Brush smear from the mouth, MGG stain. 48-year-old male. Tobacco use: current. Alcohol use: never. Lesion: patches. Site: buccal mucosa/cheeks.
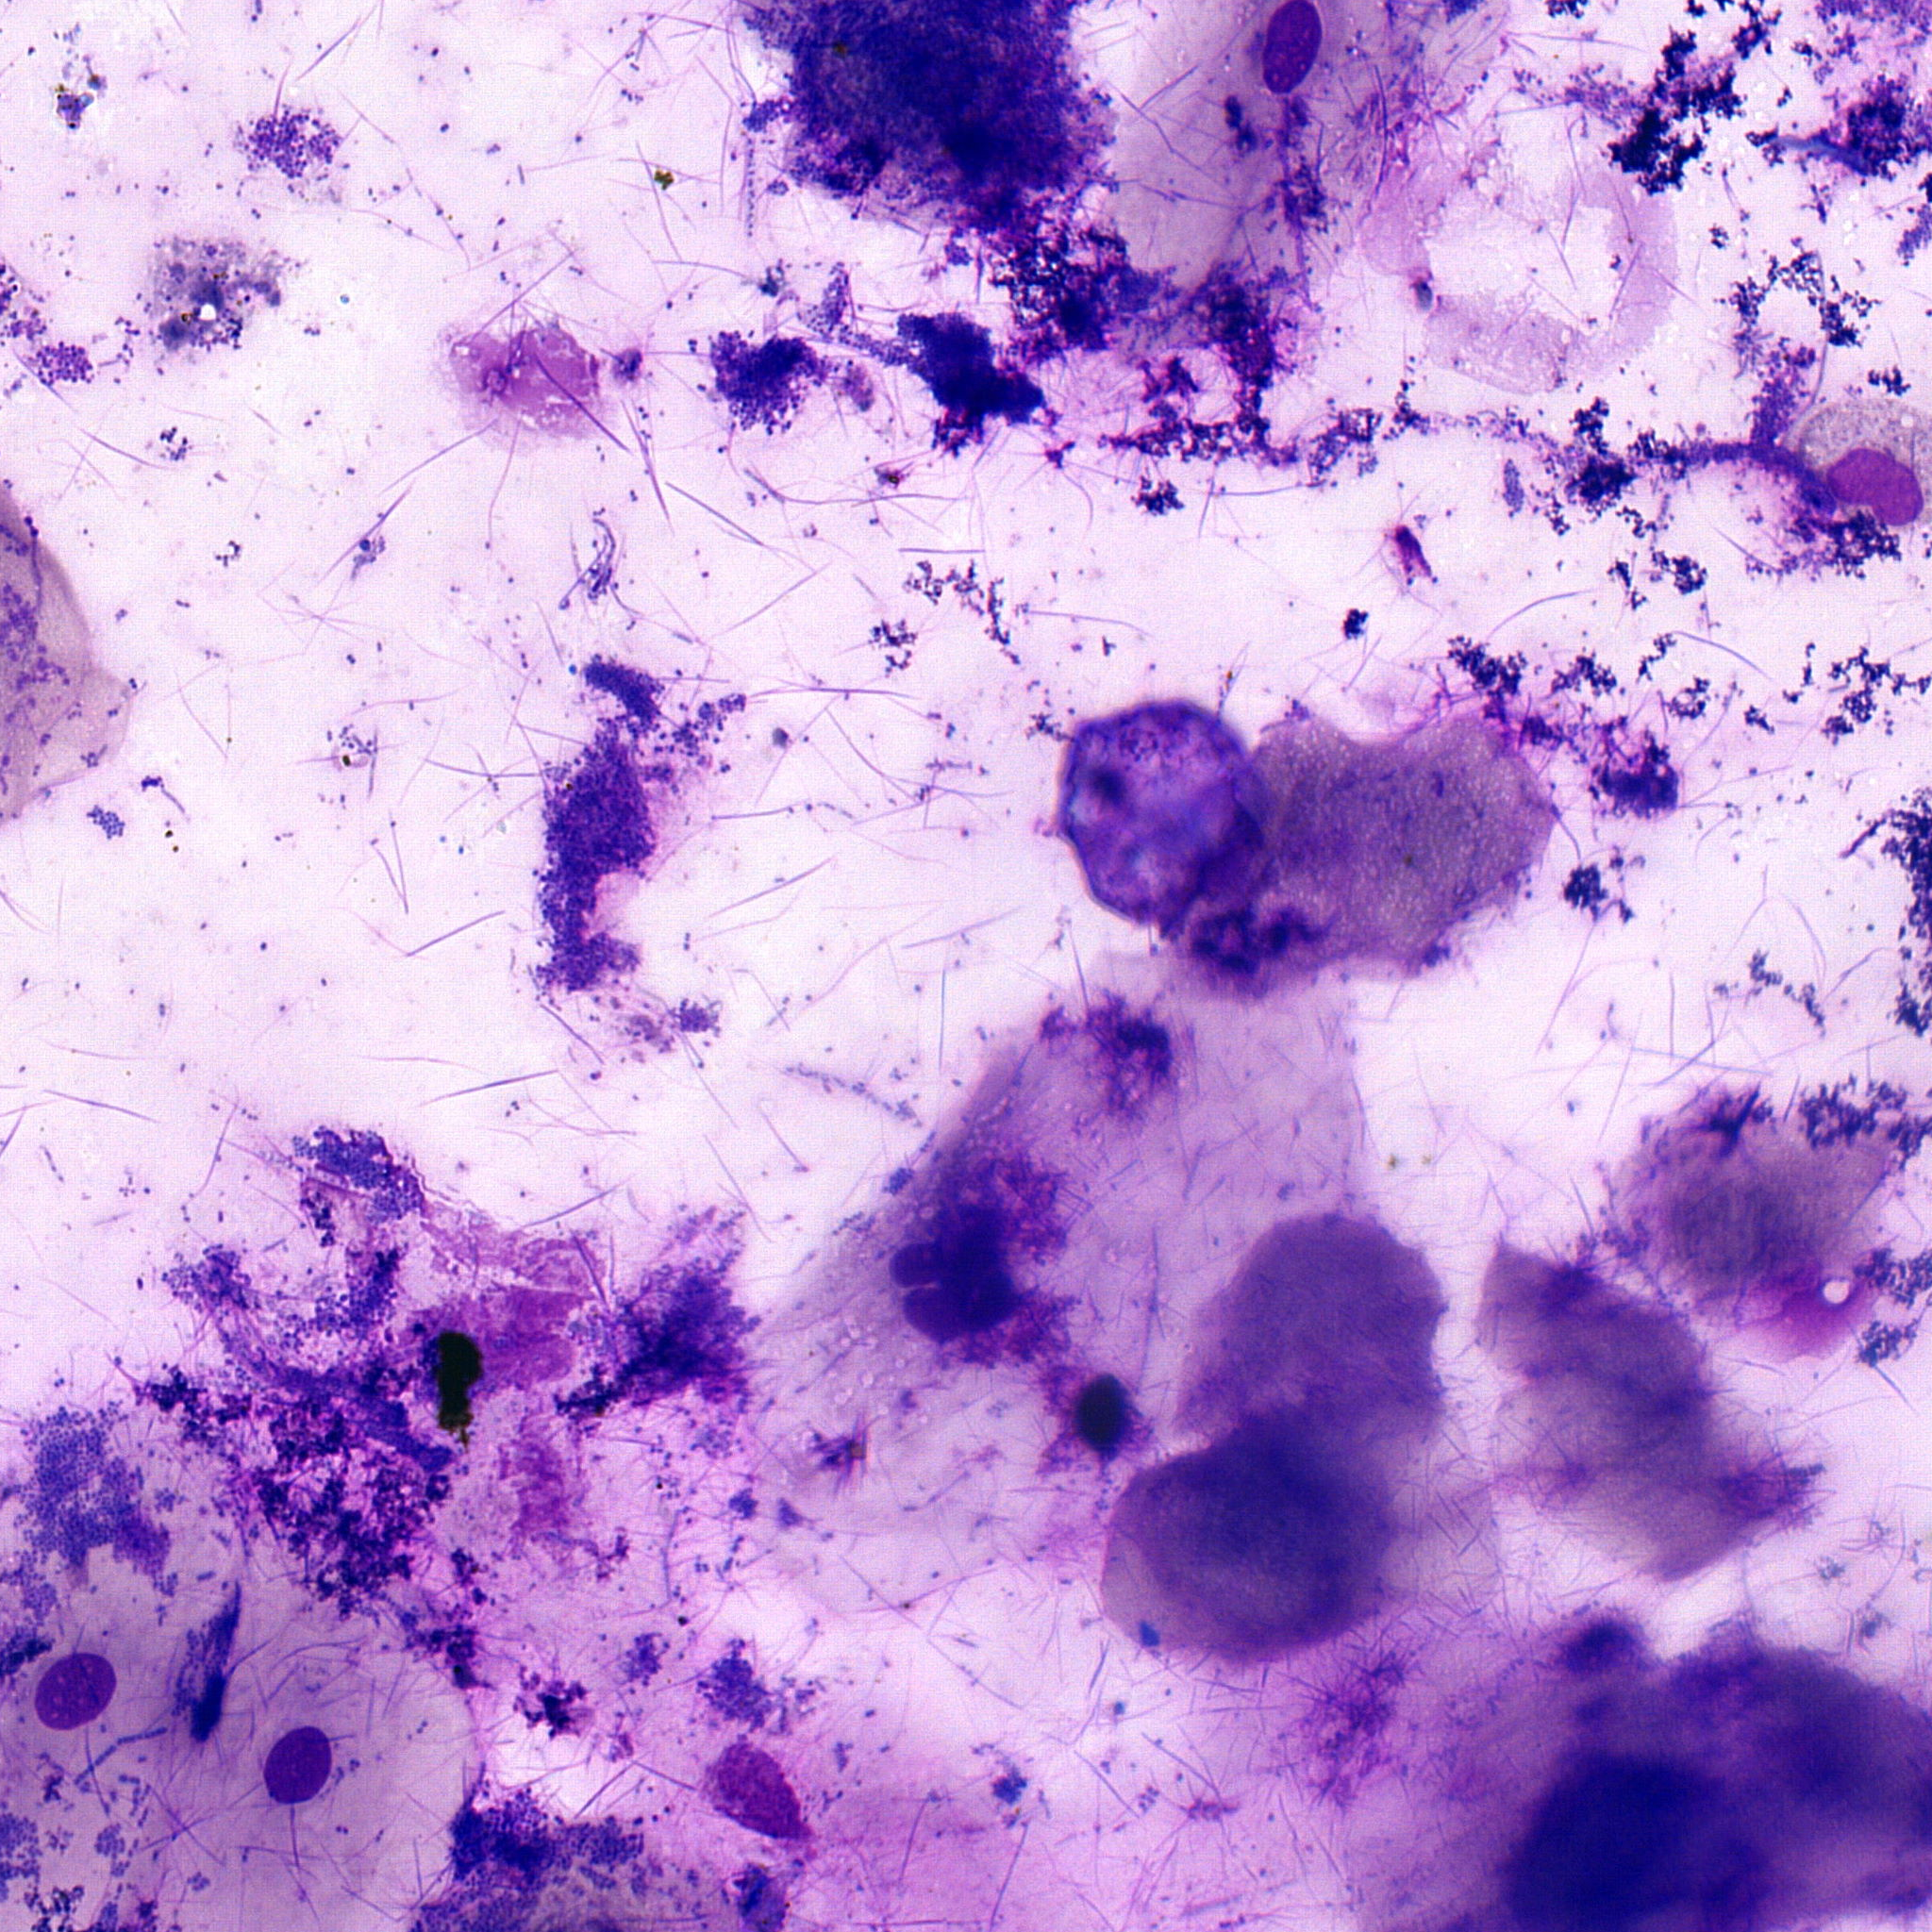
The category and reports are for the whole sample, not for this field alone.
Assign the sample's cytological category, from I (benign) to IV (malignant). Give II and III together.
Category I: normal or benign squamous epithelial cells, no cytological atypia.
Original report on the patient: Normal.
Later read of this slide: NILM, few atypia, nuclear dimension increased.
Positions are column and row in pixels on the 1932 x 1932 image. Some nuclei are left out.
Nuclei: column 1291, row 47; column 914, row 1266; column 932, row 1315; column 1101, row 1418; column 1598, row 1649; column 75, row 1690; column 297, row 1765; column 755, row 1792